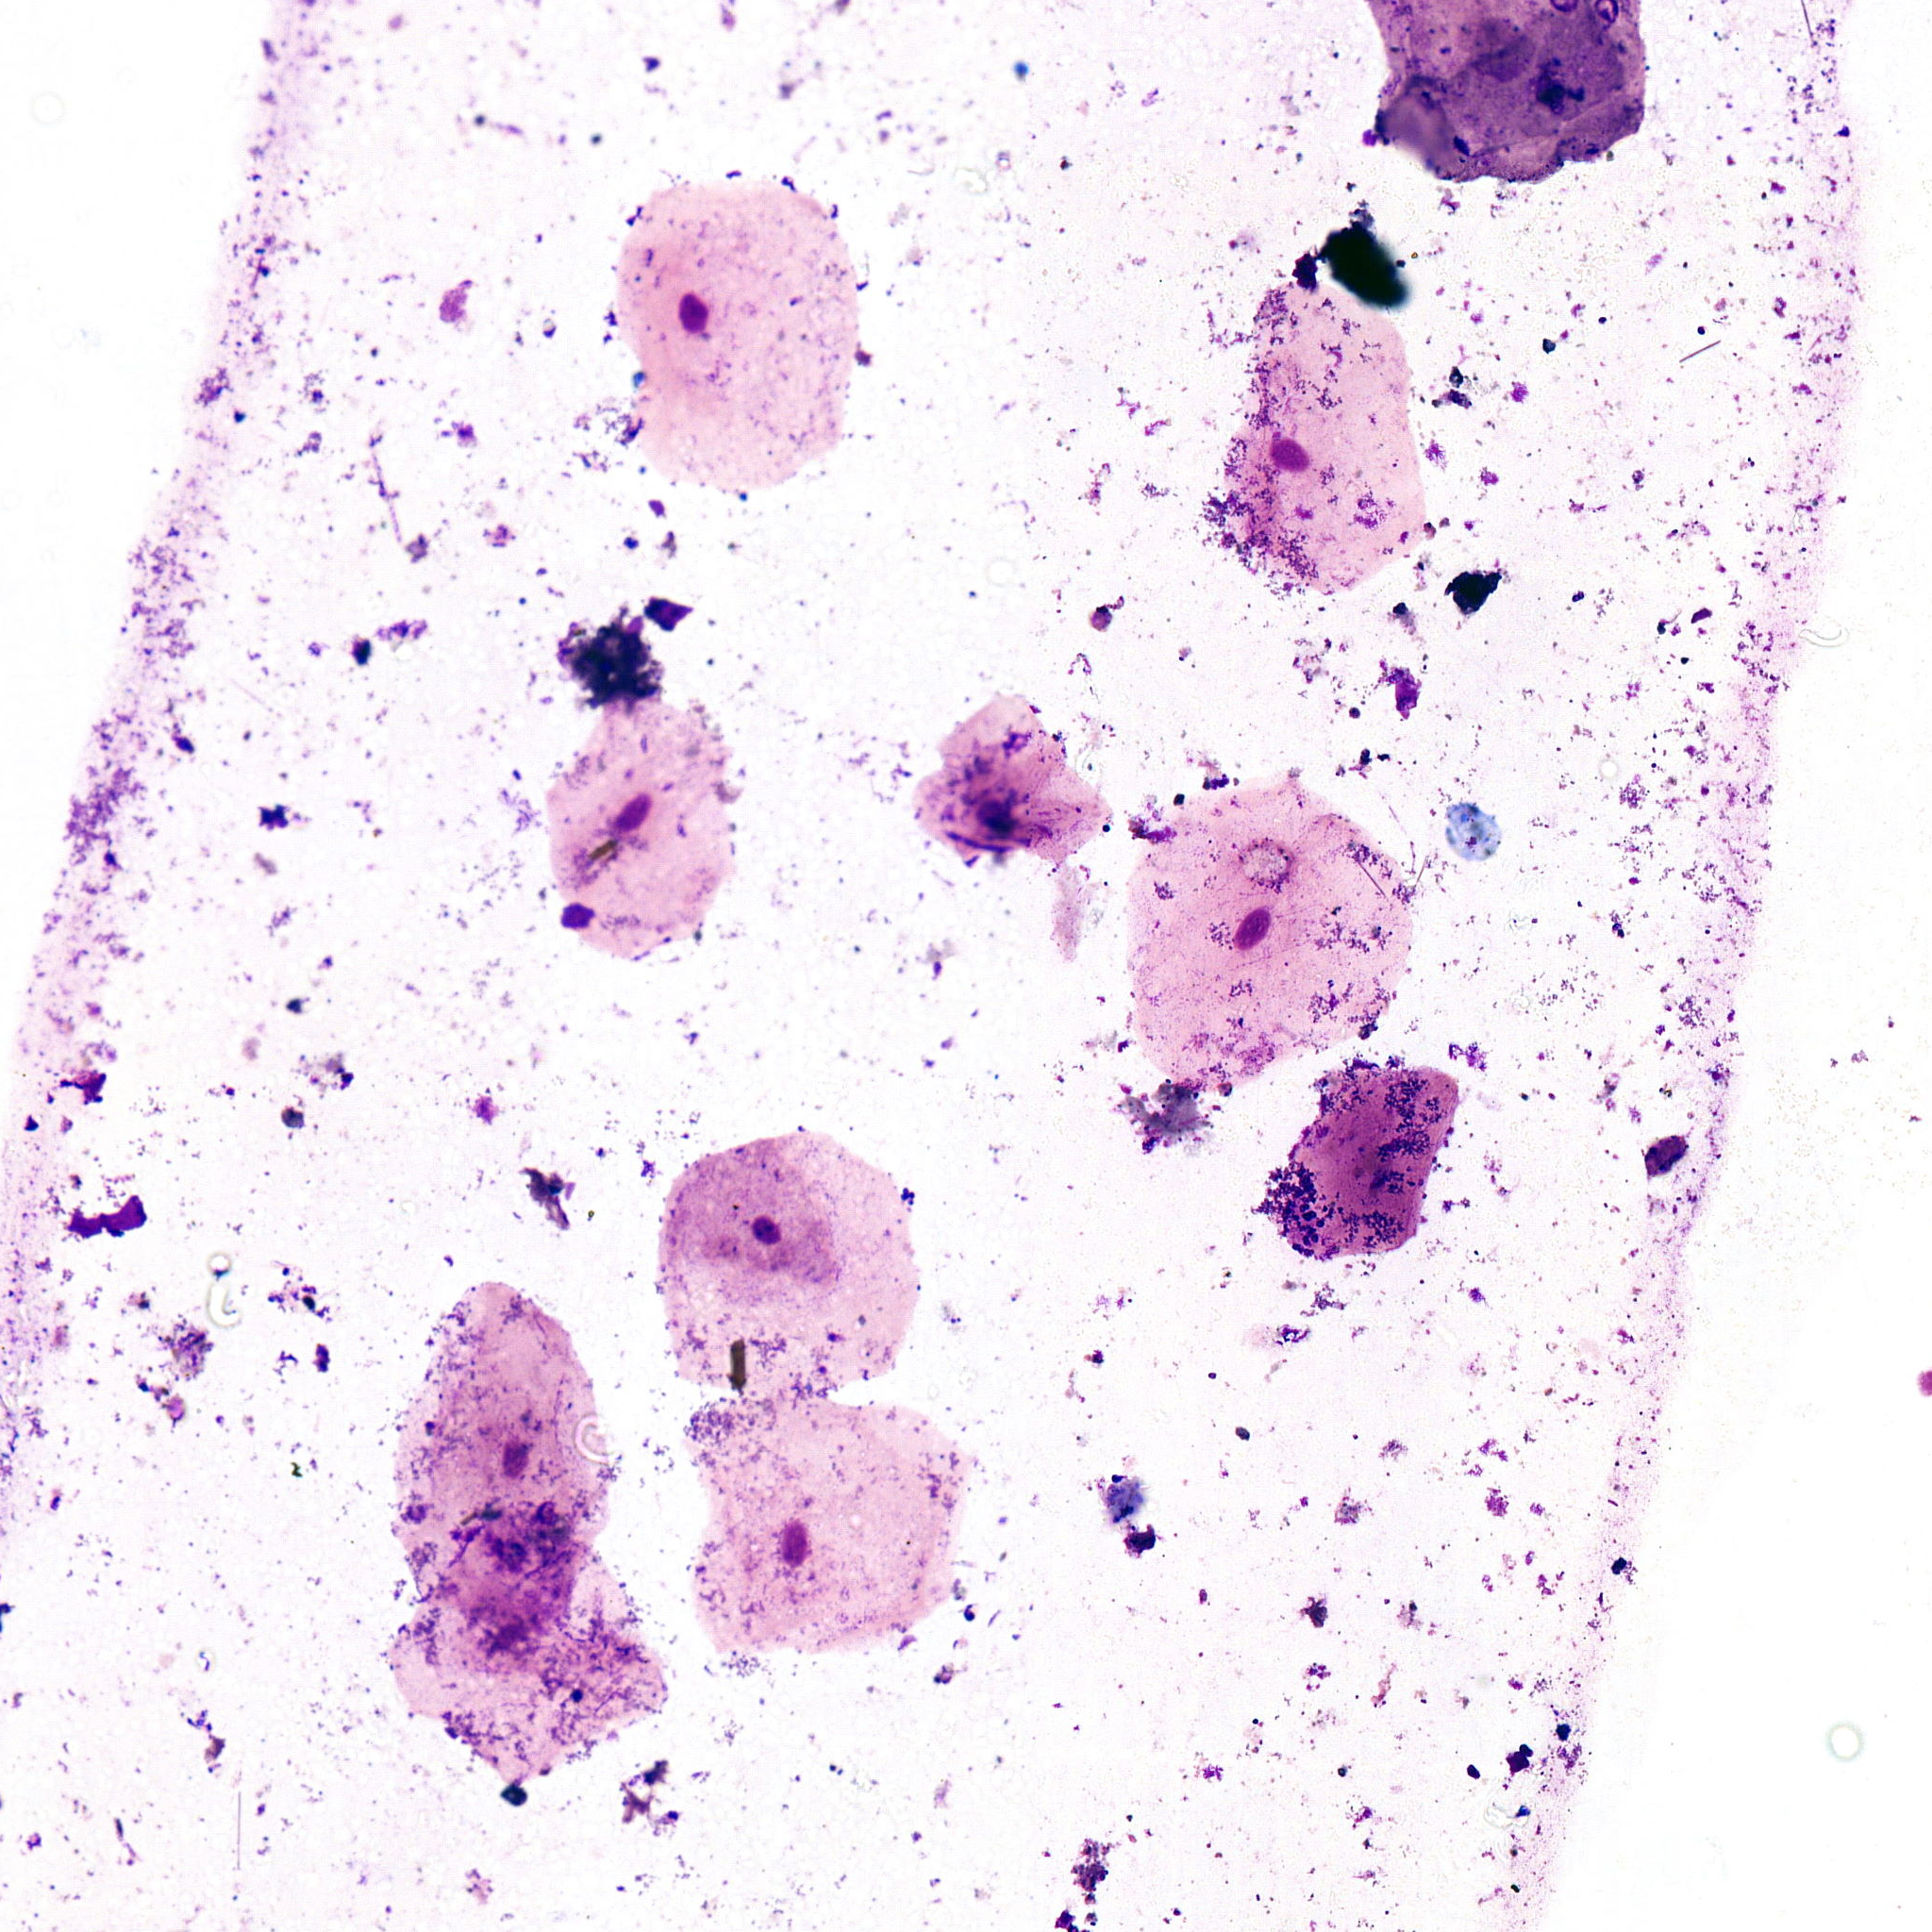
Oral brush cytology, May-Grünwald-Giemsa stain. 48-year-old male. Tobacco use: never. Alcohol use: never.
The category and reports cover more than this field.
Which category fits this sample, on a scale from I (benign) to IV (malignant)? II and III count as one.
Category I: normal or benign squamous epithelial cells, no cytological atypia.
First report, for the patient: Normal.
Second report, for this slide: NILM.
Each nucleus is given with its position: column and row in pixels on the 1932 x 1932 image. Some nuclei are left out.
Nuclei: column 1500, row 48; column 694, row 312; column 1292, row 455; column 633, row 812; column 998, row 818; column 1252, row 928; column 766, row 1230; column 515, row 1456; column 794, row 1543